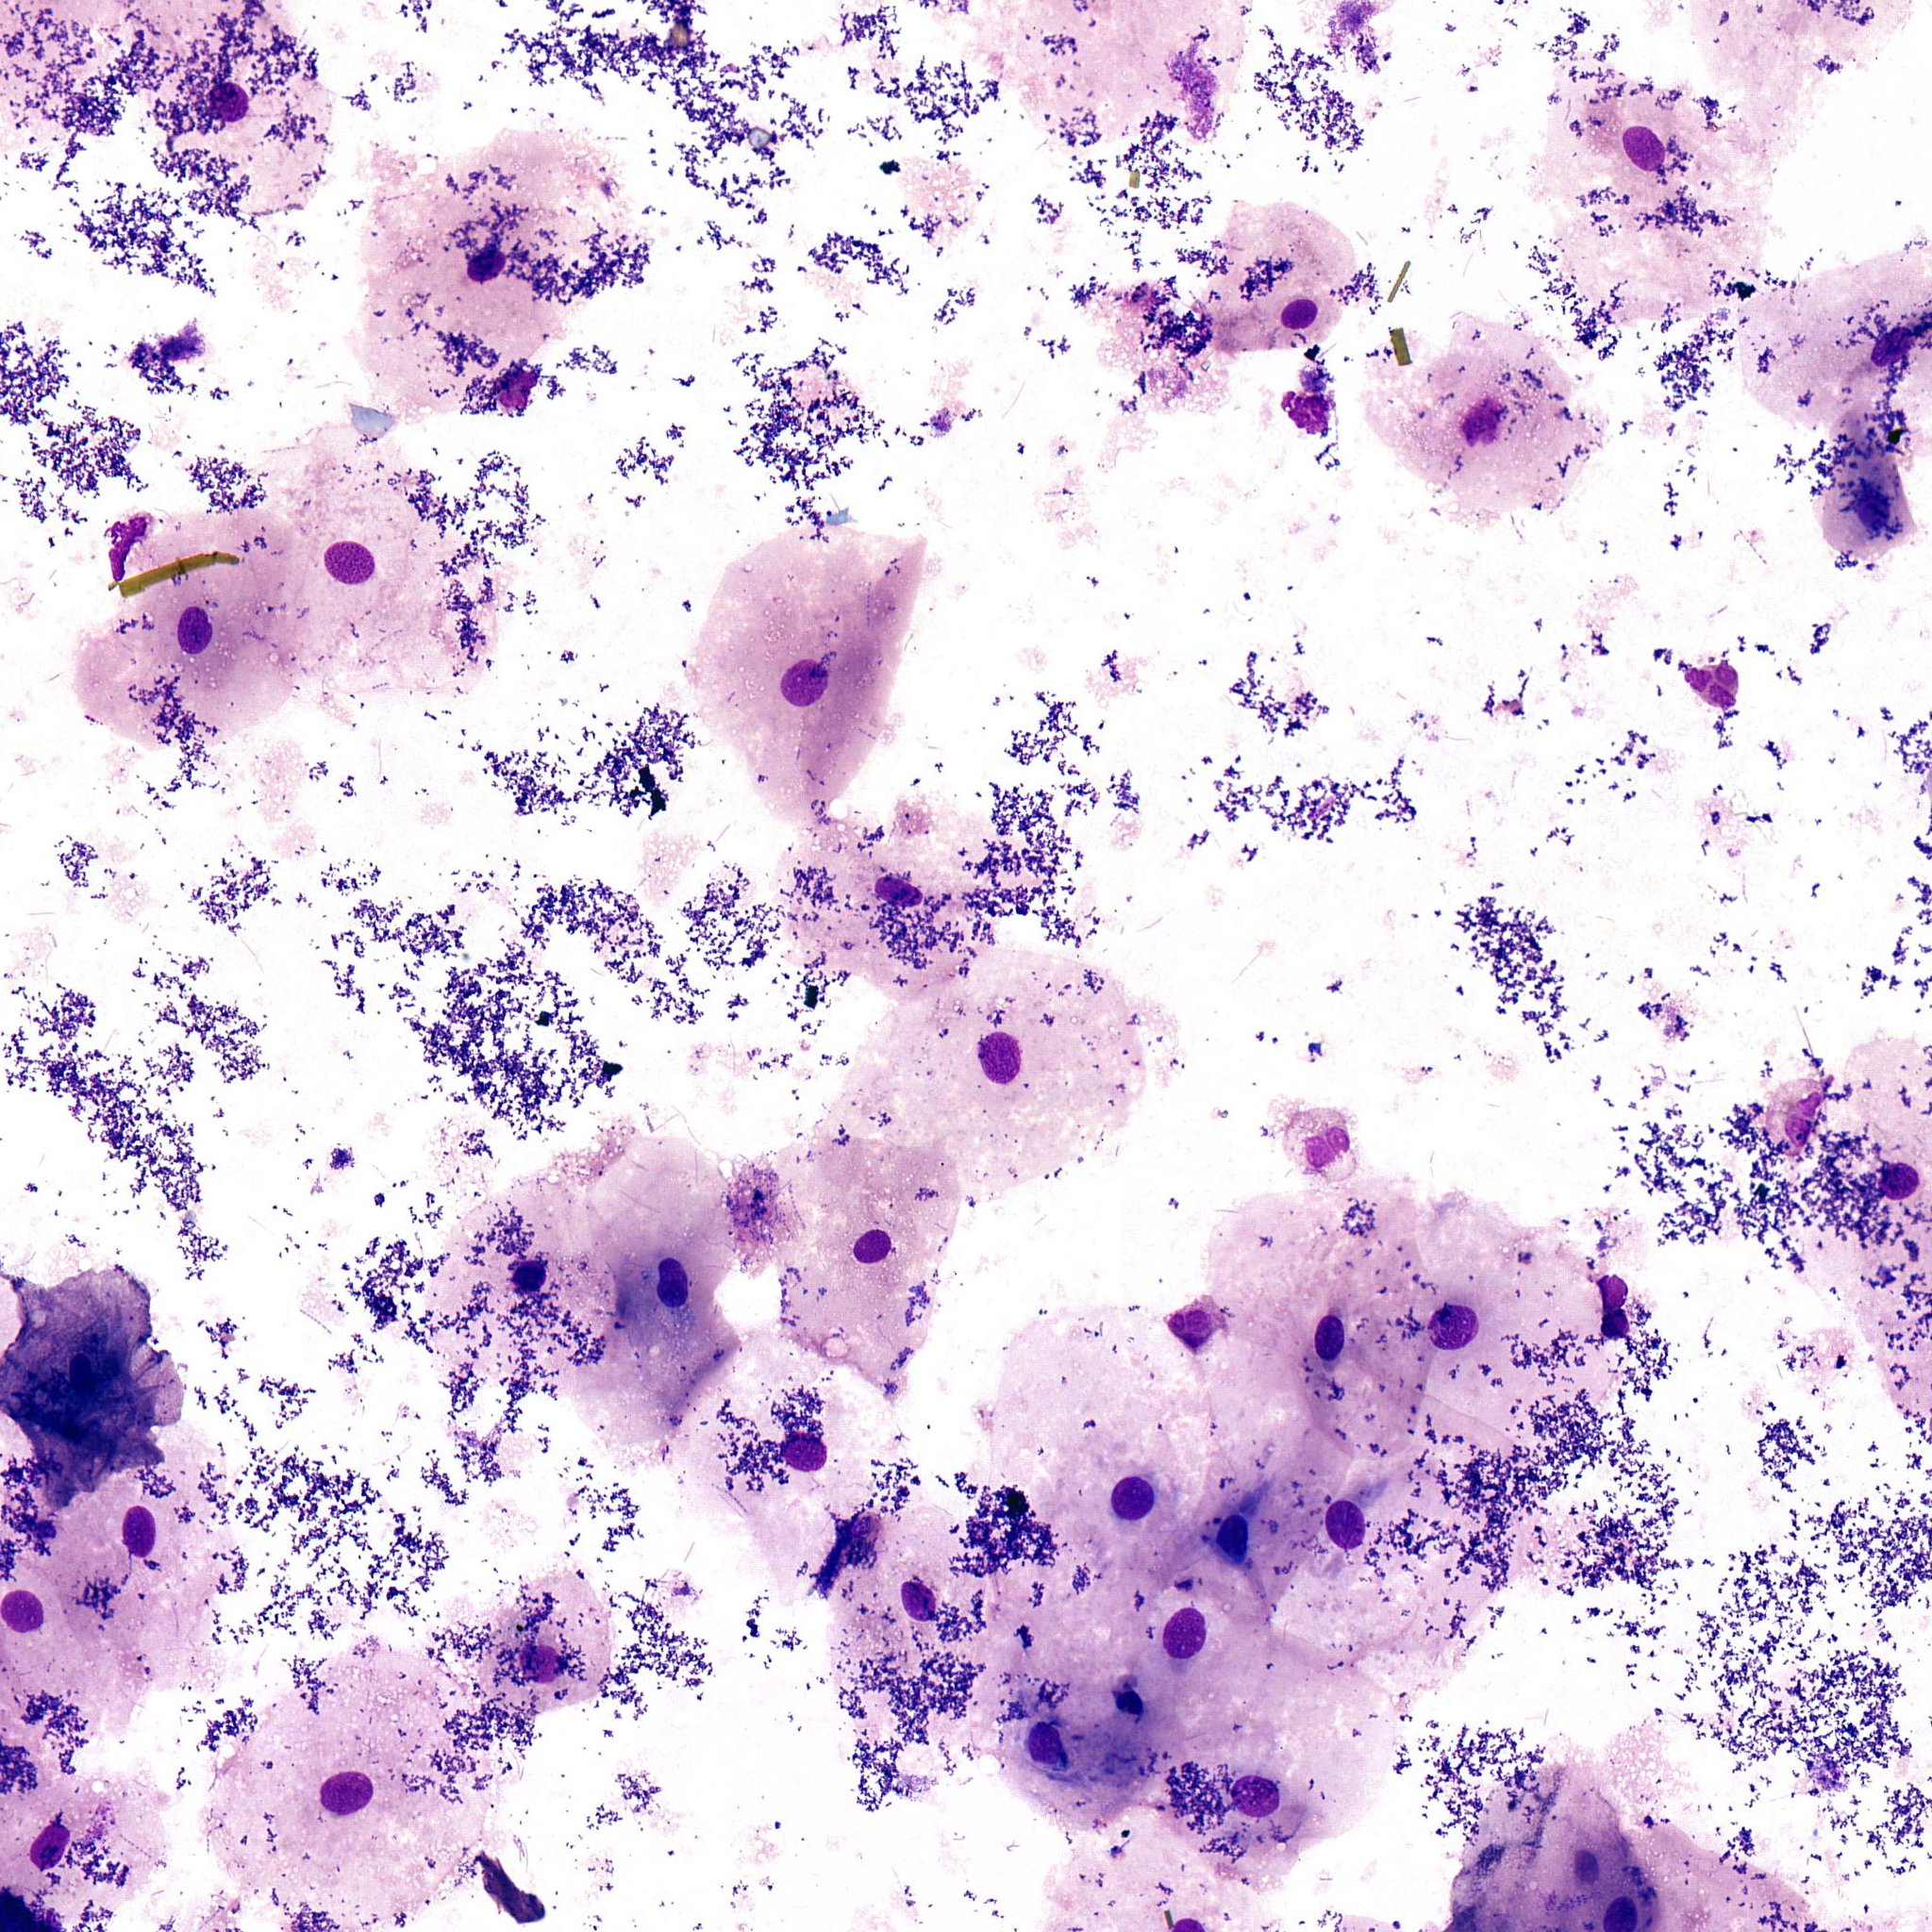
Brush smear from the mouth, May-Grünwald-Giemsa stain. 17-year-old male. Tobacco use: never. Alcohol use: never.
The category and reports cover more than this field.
Cytological category of the sample: I of IV, benign squamous cells without atypia.
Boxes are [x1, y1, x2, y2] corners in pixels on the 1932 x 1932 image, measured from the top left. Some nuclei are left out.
Nuclei: [208, 83, 247, 122]; [1624, 126, 1665, 172]; [468, 249, 507, 283]; [1280, 299, 1317, 329]; [1463, 398, 1503, 447]; [325, 541, 374, 585]; [179, 607, 210, 653]; [781, 659, 827, 706]; [979, 1032, 1021, 1084]; [1879, 1163, 1920, 1200]; [854, 1229, 891, 1264]; [513, 1261, 546, 1293]; [657, 1257, 688, 1307]; [1428, 1306, 1478, 1351]; [1315, 1315, 1345, 1360]; [783, 1432, 826, 1471]; [1109, 1476, 1155, 1521]; [1324, 1499, 1366, 1552]; [123, 1506, 156, 1557]; [1216, 1516, 1247, 1563]; [900, 1580, 938, 1623]; [0, 1591, 45, 1635]; [1162, 1607, 1206, 1658]; [522, 1645, 562, 1683]; [1028, 1724, 1064, 1764]; [320, 1771, 375, 1816]; [1230, 1775, 1279, 1816]; [29, 1823, 70, 1871]; [1574, 1852, 1600, 1884]; [1604, 1898, 1638, 1932]; [1171, 1918, 1205, 1932]
First report, for the patient: Normal.
Second report, for this slide: NILM.